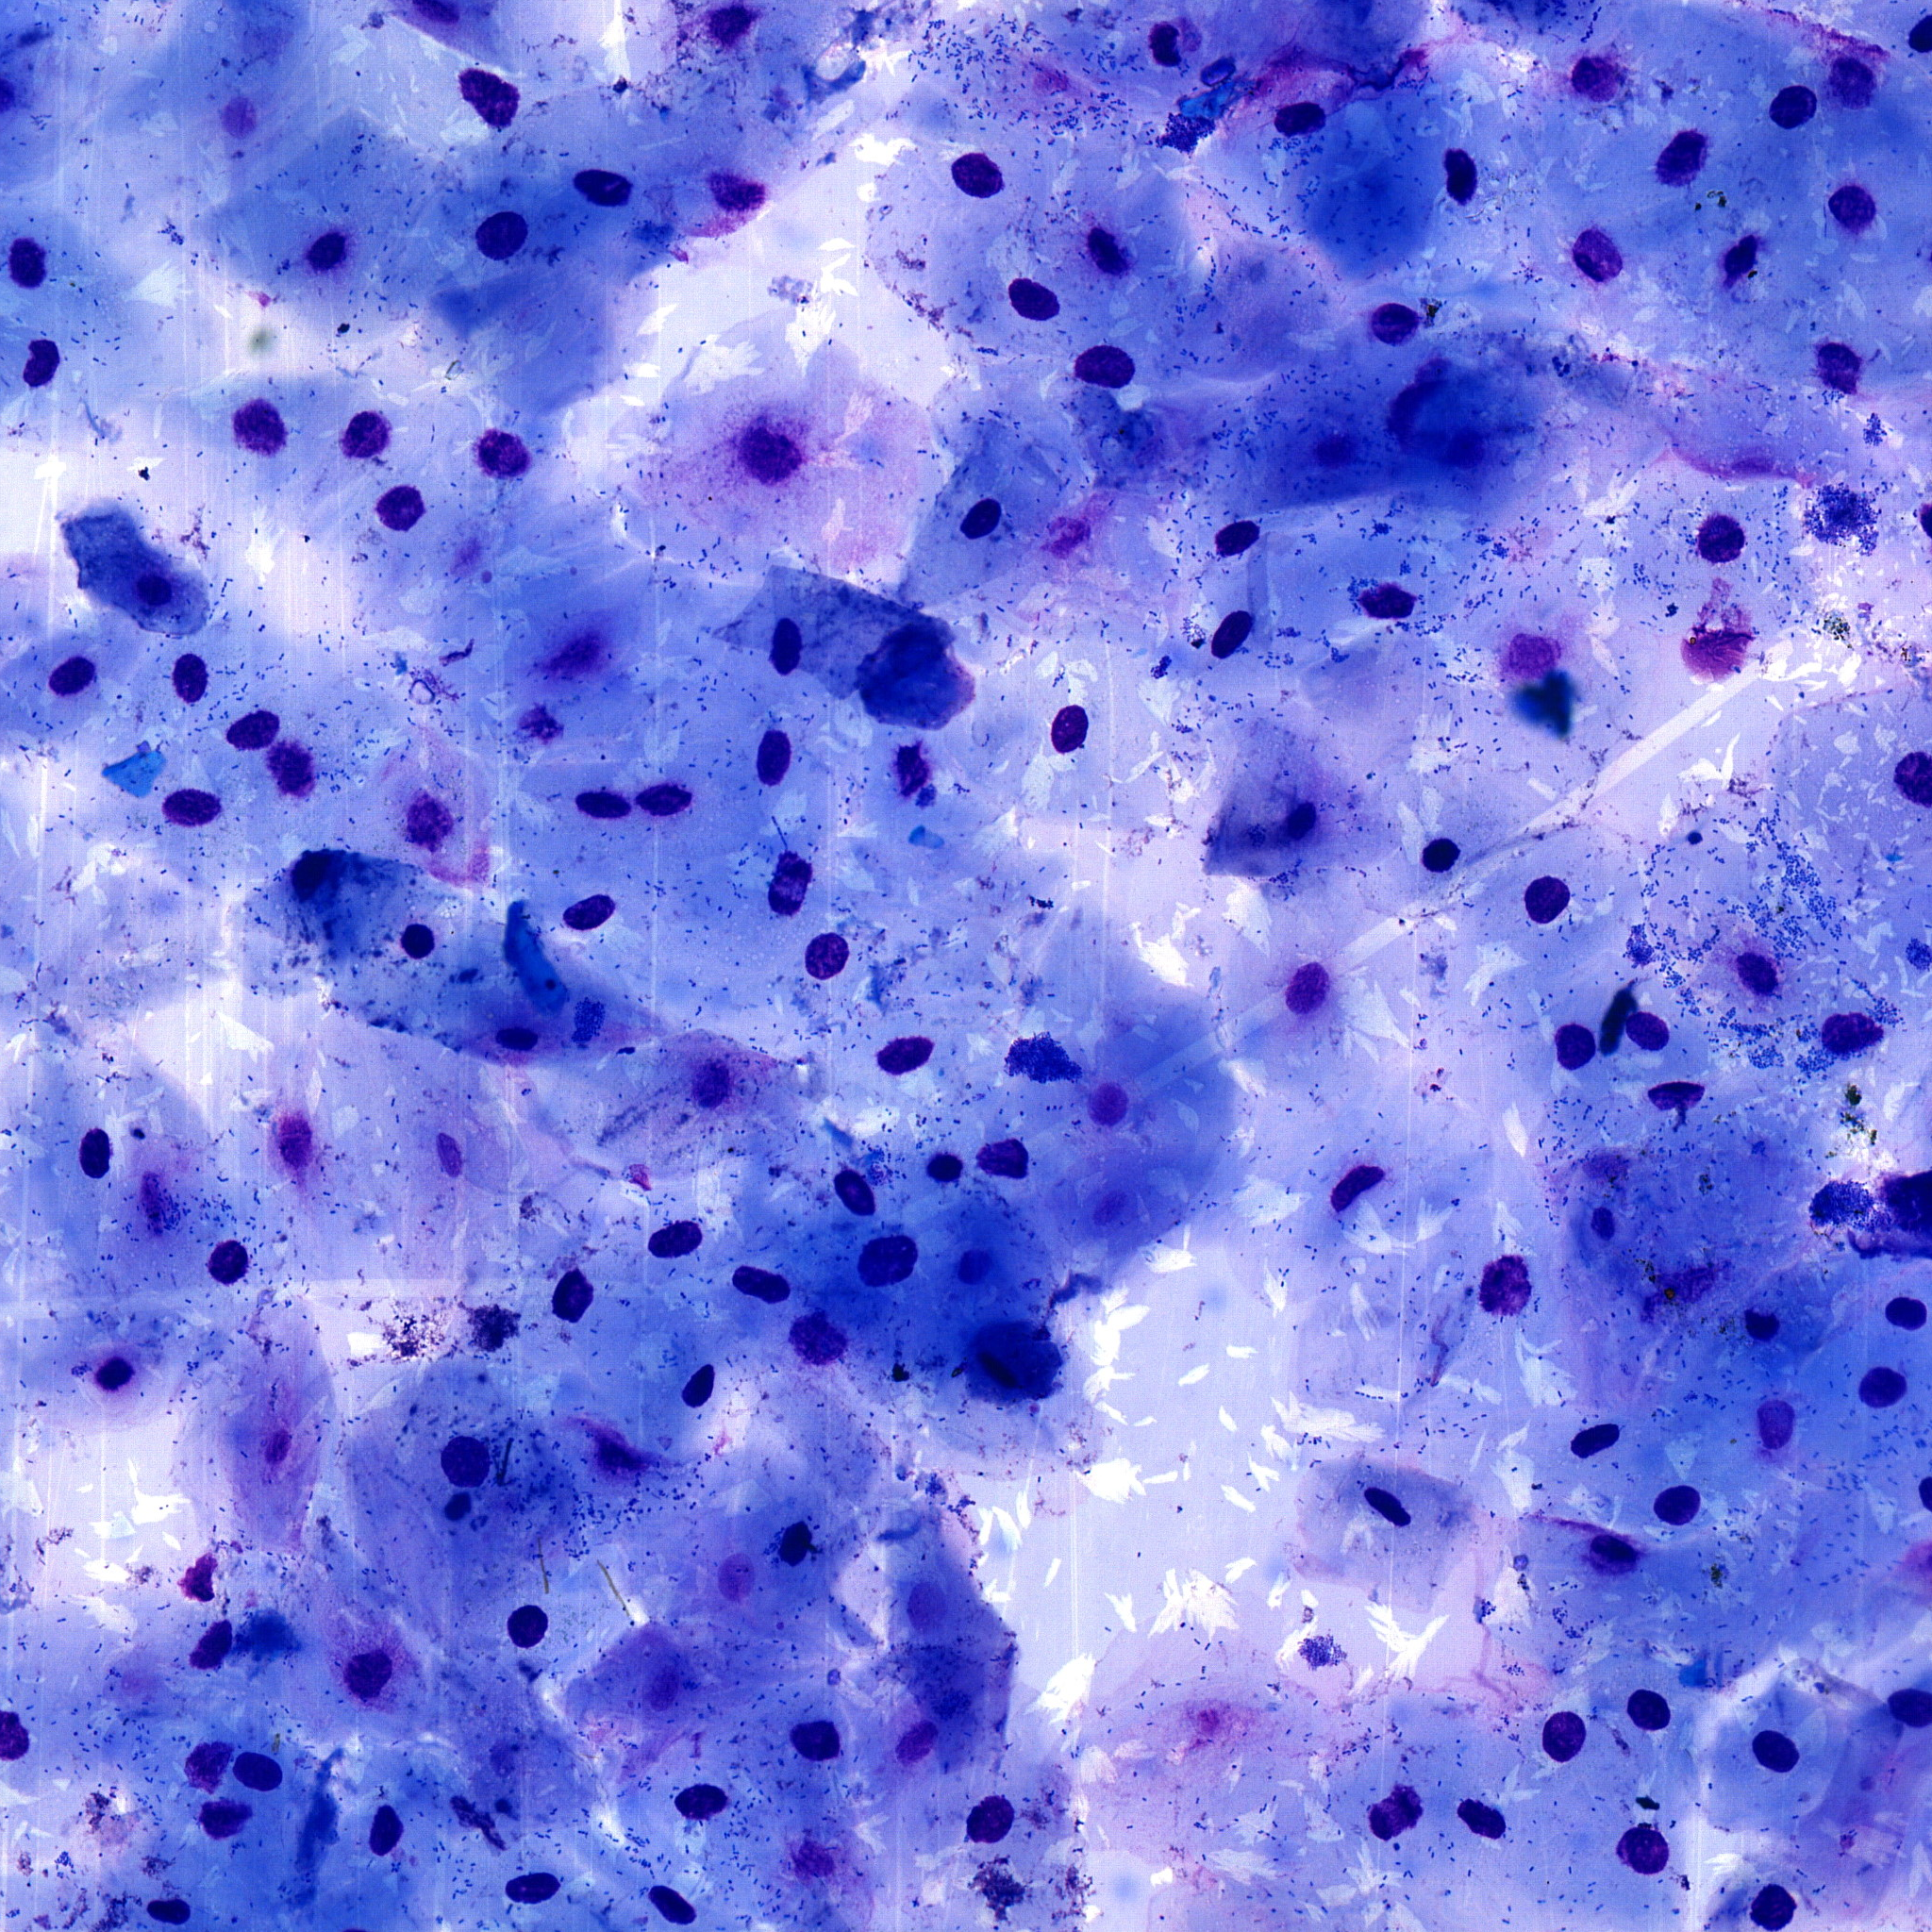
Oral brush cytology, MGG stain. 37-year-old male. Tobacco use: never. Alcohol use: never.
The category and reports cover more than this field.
Sample category I (scale I to IV): benign squamous cells without atypia.
First report, for the patient: Superficial squamous epithelial cells in an amorphous background.
Second report, for this slide: NILM.
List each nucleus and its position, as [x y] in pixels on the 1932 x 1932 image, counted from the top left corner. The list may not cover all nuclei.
Nuclei: [1165 43]; [1852 81]; [489 98]; [1793 106]; [1300 119]; [1682 158]; [977 175]; [1460 176]; [602 187]; [1851 209]; [501 235]; [327 251]; [1108 251]; [1596 255]; [27 262]; [1033 299]; [1396 324]; [41 363]; [1104 367]; [1839 367]; [259 426]; [364 434]; [1463 448]; [502 453]; [771 455]; [400 508]; [980 518]; [1237 538]; [1721 538]; [153 591]; [1232 634]; [785 646]; [1530 657]; [72 676]; [189 678]; [1070 729]; [252 730]; [774 757]; [1914 779]; [664 799]; [603 804]; [191 808]; [1299 821]; [1440 855]; [312 875]; [790 883]; [1547 900]; [589 912]; [417 941]; [826 956]; [1756 974]; [1307 988]; [1647 1031]; [1851 1034]; [516 1039]; [1575 1046]; [905 1055]; [713 1085]; [1676 1095]; [95 1153]; [450 1155]; [1002 1158]; [944 1167]; [854 1191]; [1603 1224]; [675 1239]; [888 1260]; [227 1262]; [976 1266]; [761 1284]; [1505 1285]; [572 1295]; [1905 1313]; [1762 1325]; [819 1339]; [114 1373]; [698 1386]; [1882 1387]; [1775 1426]; [1595 1441]; [277 1447]; [466 1461]; [1676 1506]; [1387 1506]; [797 1542]; [927 1608]; [527 1626]; [211 1645]; [368 1675]; [1908 1707]; [1648 1710]; [15 1735]; [1564 1736]; [816 1740]; [916 1742]; [1775 1751]; [209 1766]; [257 1772]; [701 1802]; [1397 1812]; [1481 1818]; [225 1819]; [991 1819]; [386 1830]; [1642 1849]; [533 1888]; [672 1904]; [1772 1907]; [168 1910]